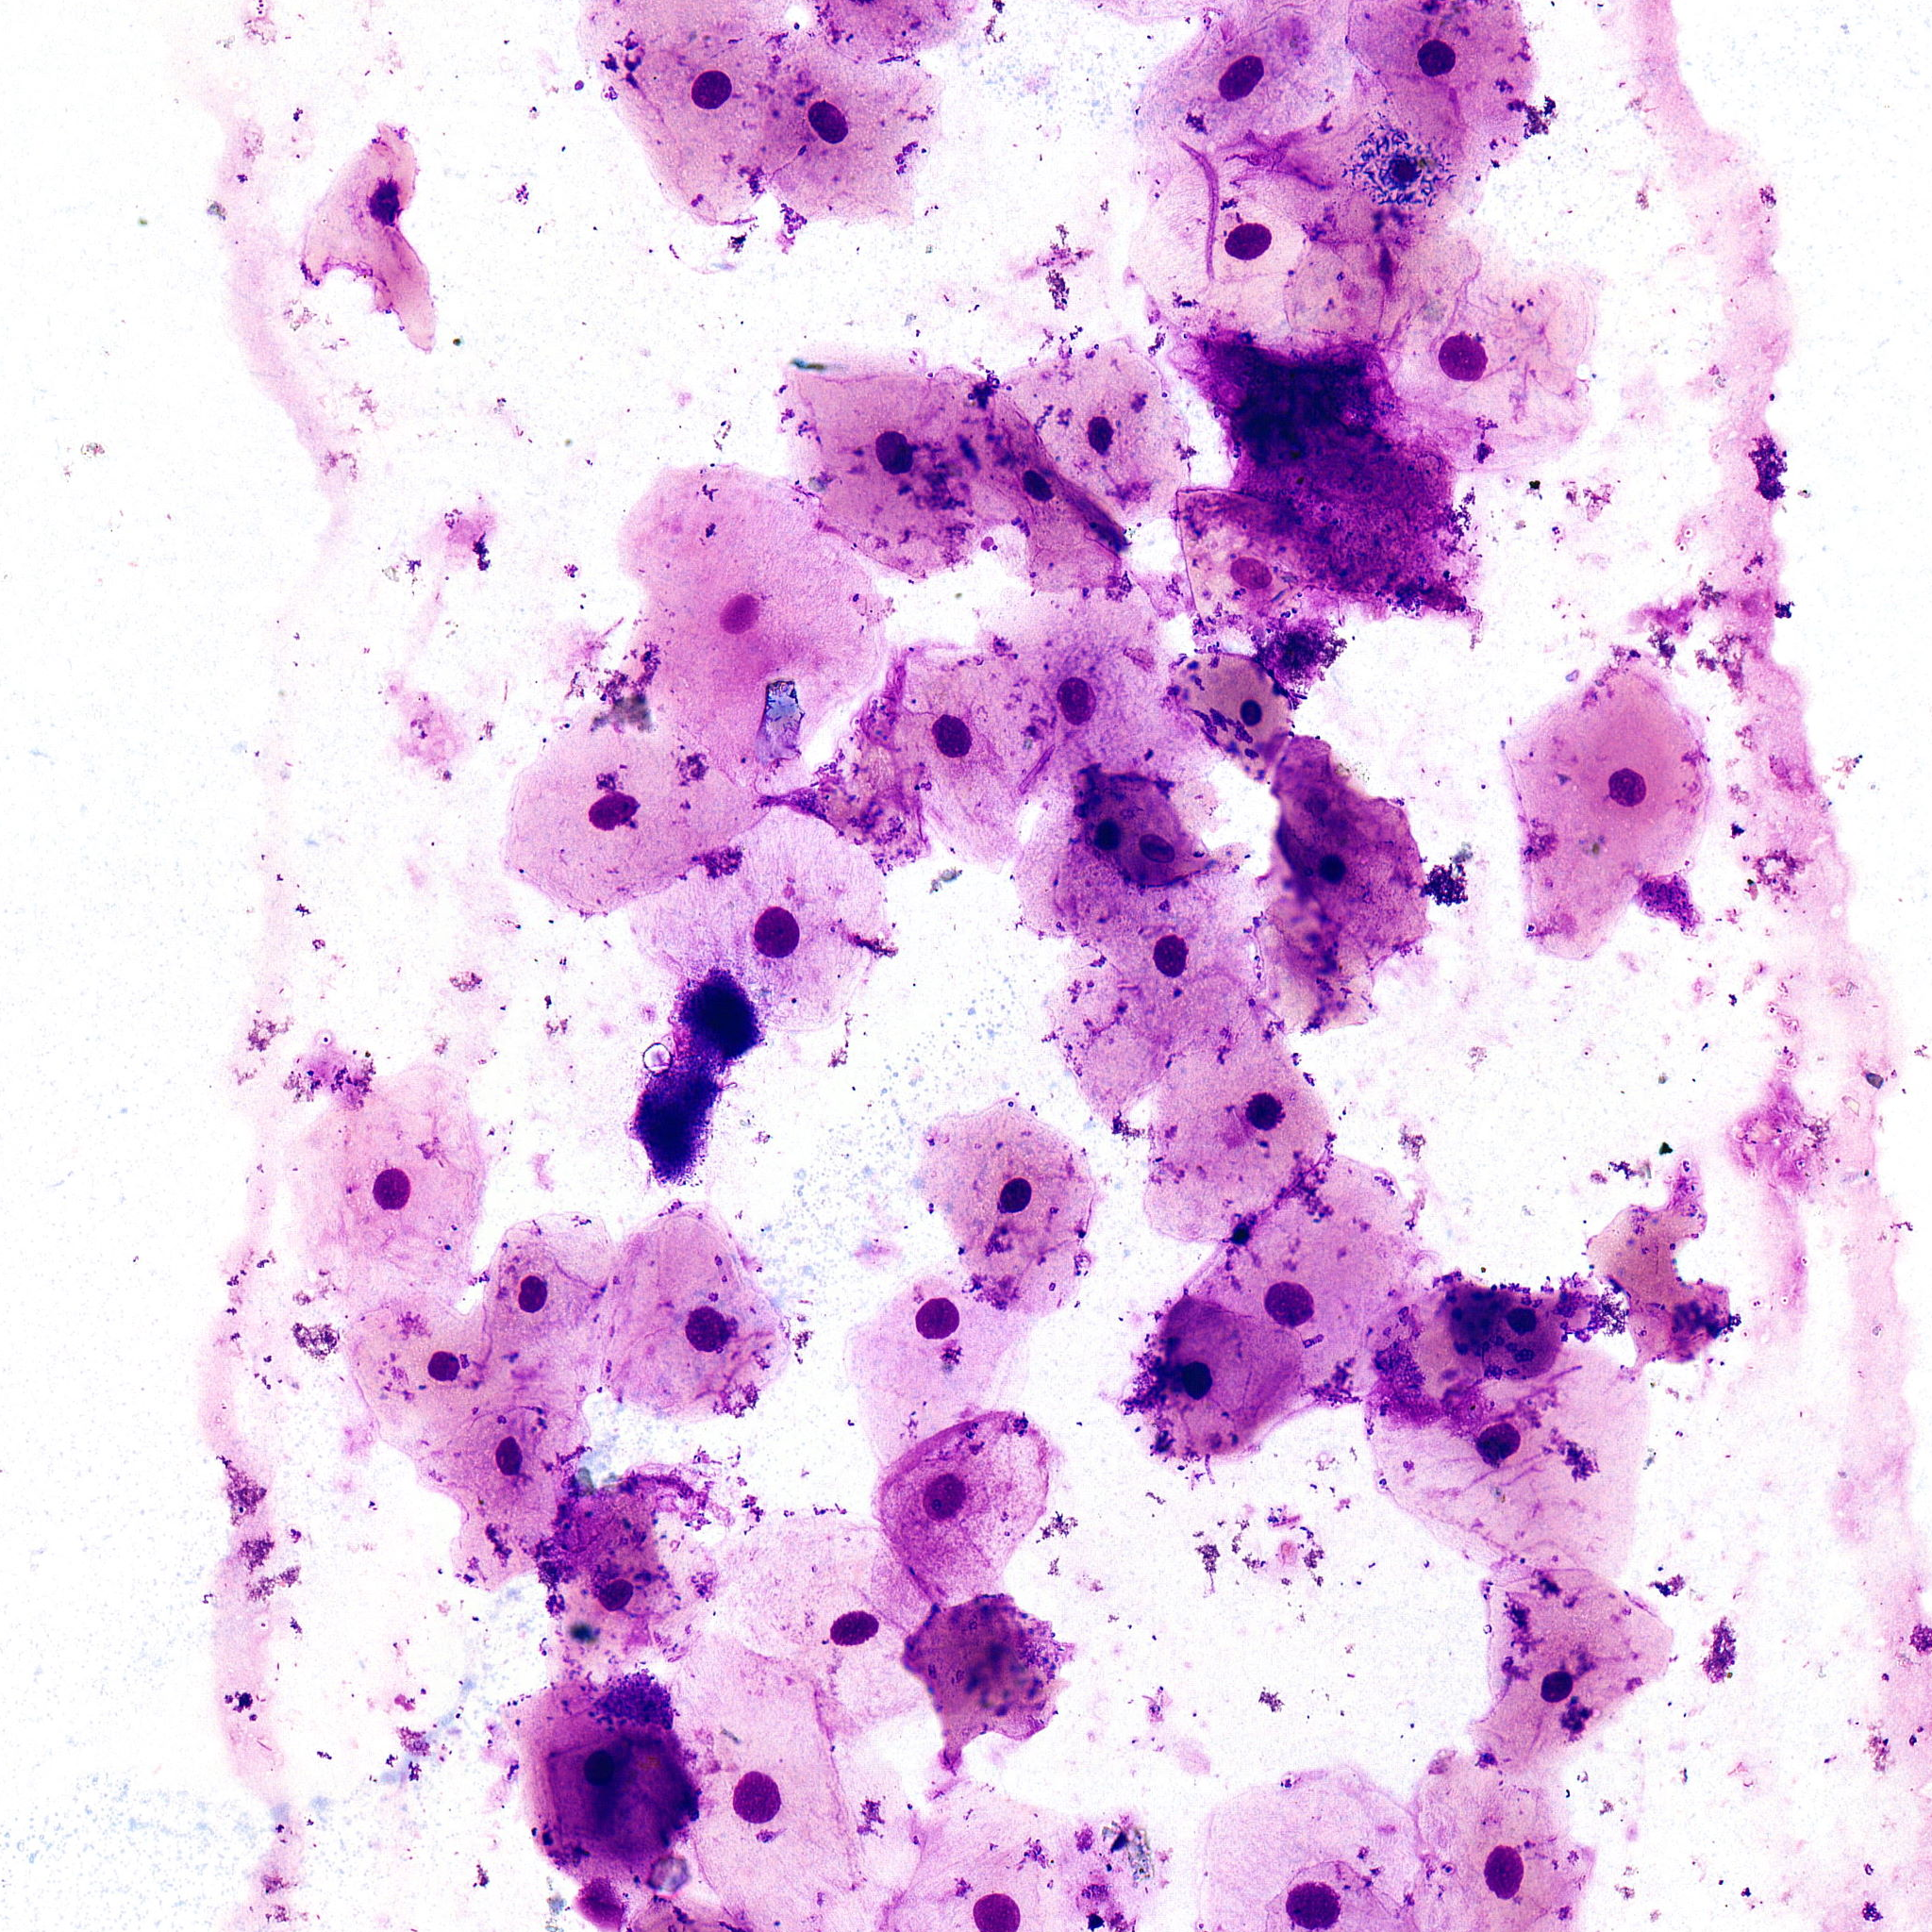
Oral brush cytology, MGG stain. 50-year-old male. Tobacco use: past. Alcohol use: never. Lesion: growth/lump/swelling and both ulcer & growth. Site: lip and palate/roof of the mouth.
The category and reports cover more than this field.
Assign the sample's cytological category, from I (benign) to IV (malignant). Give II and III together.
Category I: benign squamous cells without atypia.
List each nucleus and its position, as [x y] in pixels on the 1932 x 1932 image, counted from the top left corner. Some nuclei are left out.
Nuclei: [1436 58]; [1241 78]; [711 90]; [827 122]; [1405 171]; [384 204]; [1248 241]; [1462 356]; [1101 436]; [894 452]; [1038 486]; [1250 573]; [739 614]; [1076 701]; [1250 712]; [951 735]; [1627 787]; [614 811]; [1108 835]; [1157 848]; [1331 869]; [776 932]; [1170 955]; [1265 1111]; [391 1189]; [1014 1195]; [532 1294]; [1288 1304]; [937 1318]; [1522 1321]; [708 1329]; [443 1366]; [1198 1381]; [1497 1444]; [508 1455]; [945 1496]; [616 1594]; [854 1628]; [1557 1686]; [599 1767]; [756 1797]; [1503 1872]; [1312 1906]; [996 1913]
Patient's initial cytology report: Normal.
Review of this slide: Normal, smear quality, not good.